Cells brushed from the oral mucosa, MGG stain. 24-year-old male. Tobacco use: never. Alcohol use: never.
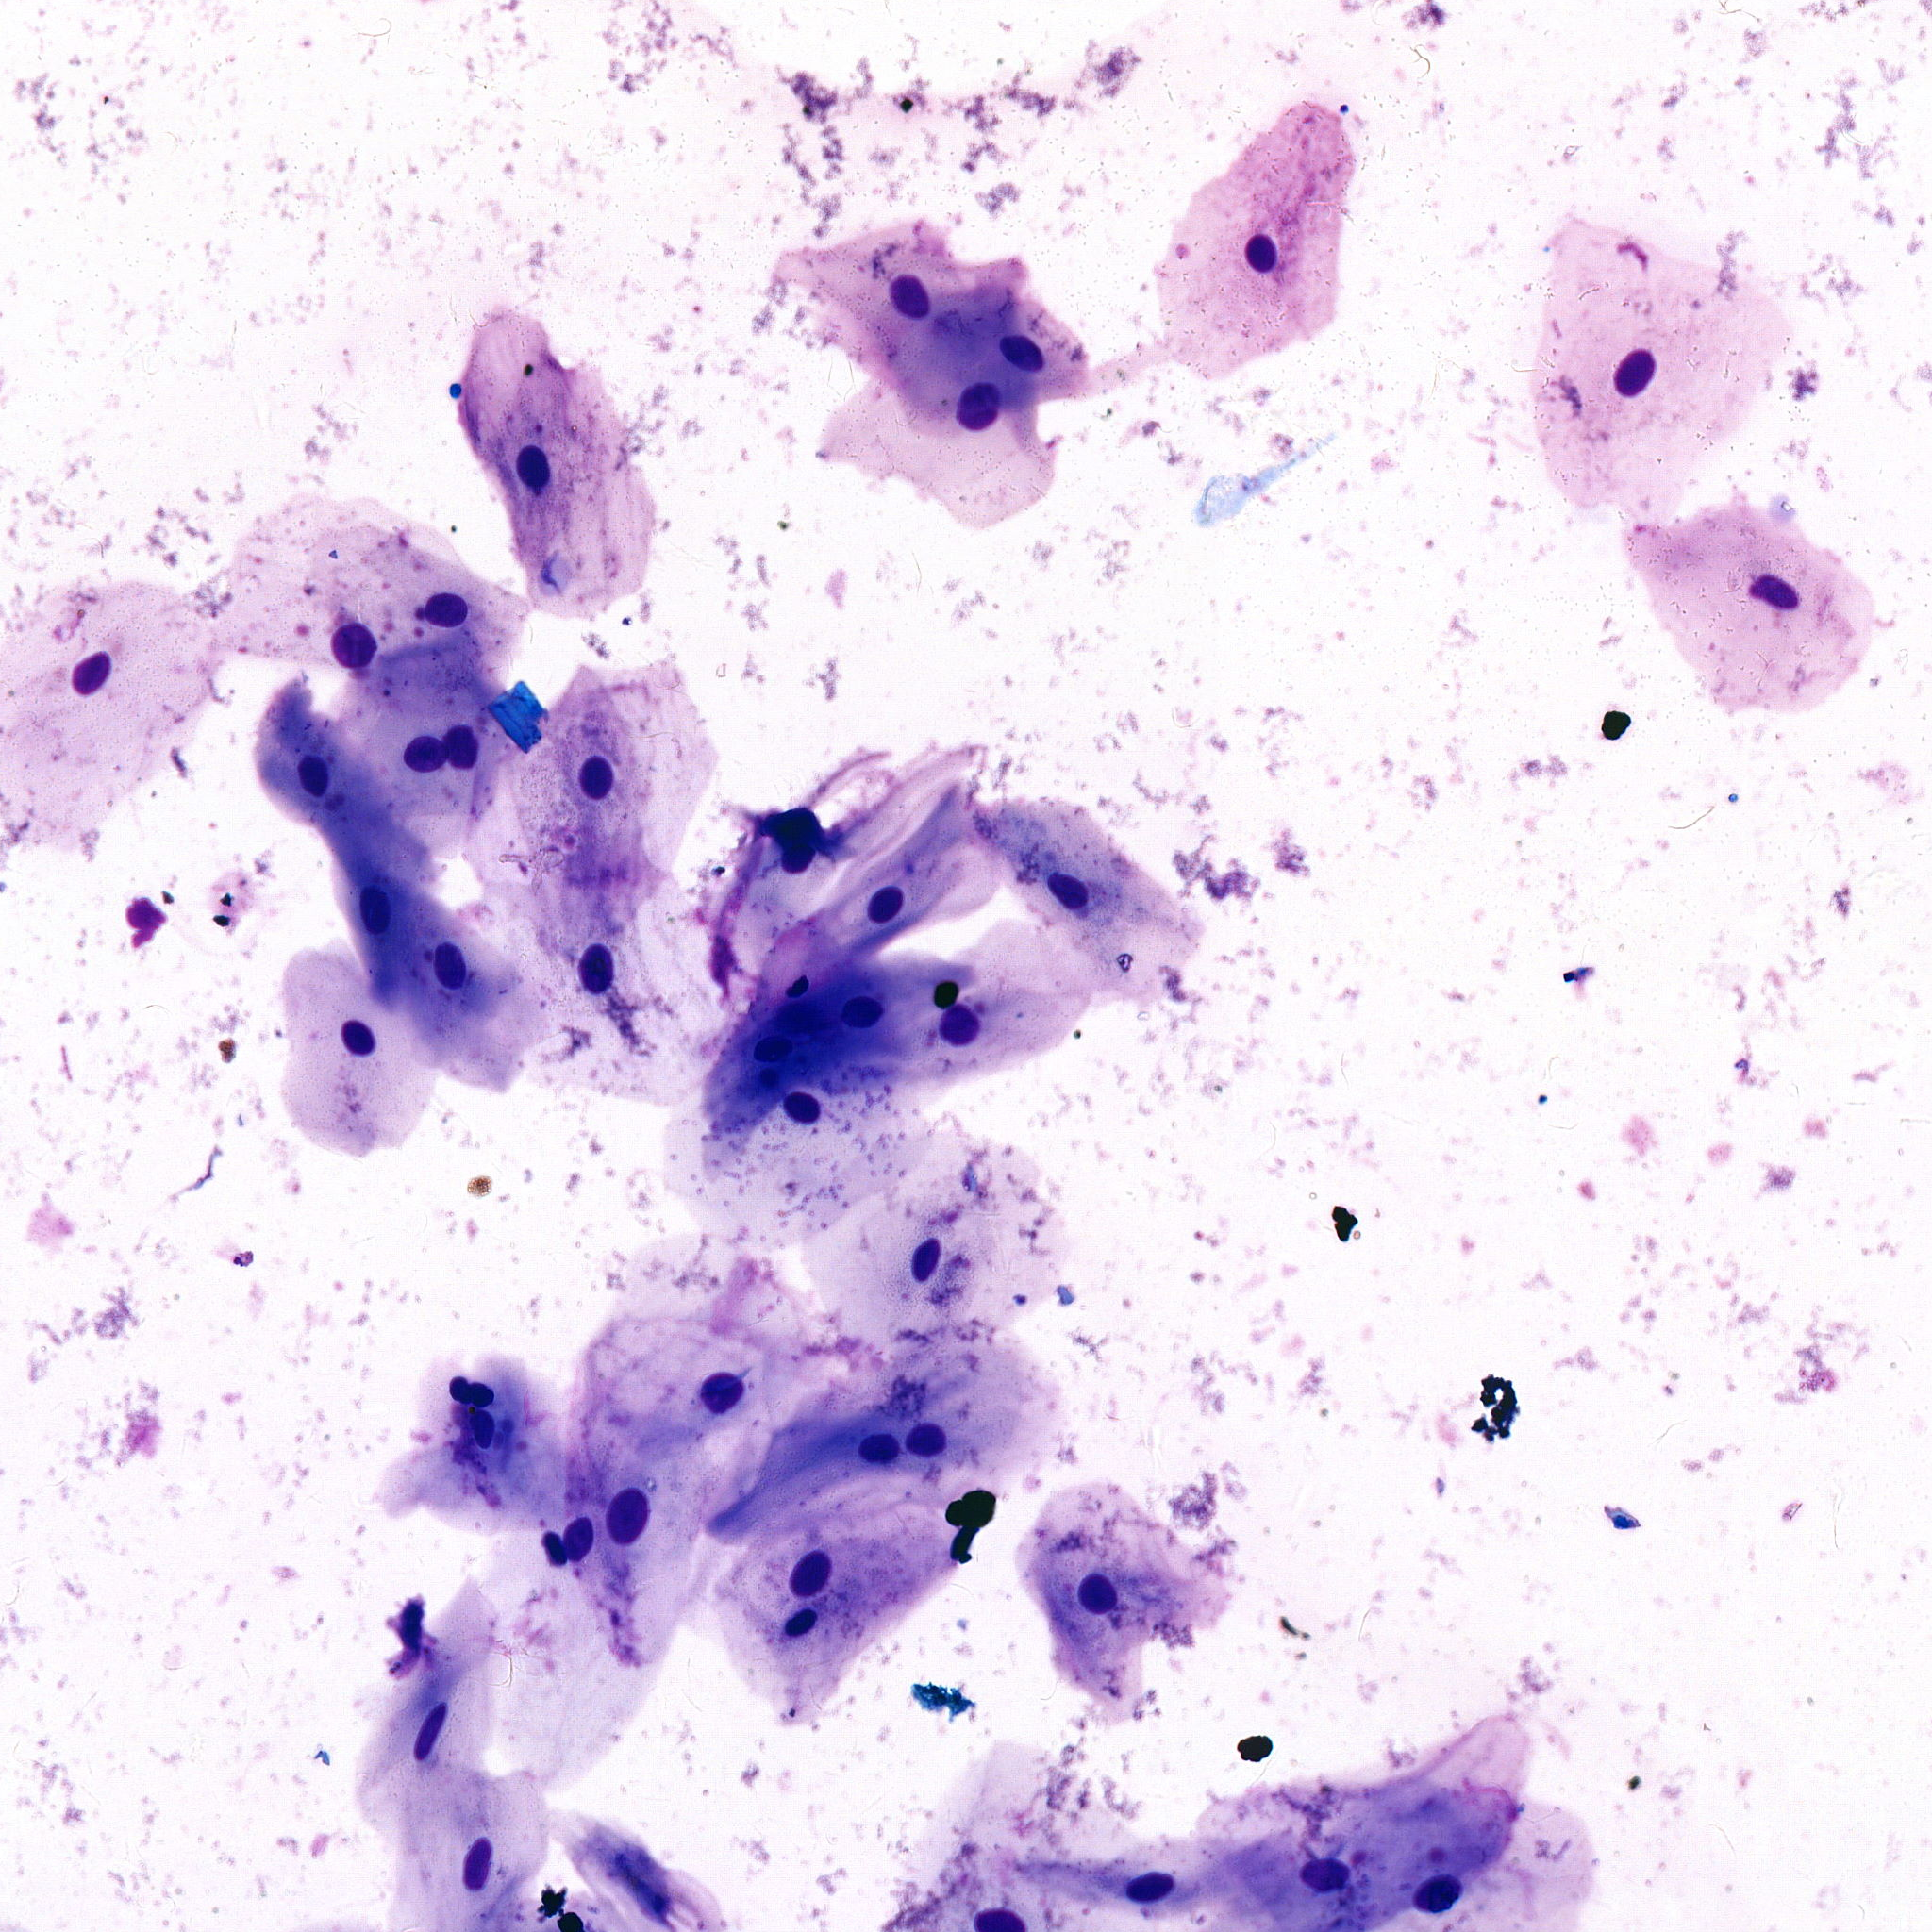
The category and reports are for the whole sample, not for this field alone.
Cytological category of the sample: I of IV, benign squamous cells without atypia.
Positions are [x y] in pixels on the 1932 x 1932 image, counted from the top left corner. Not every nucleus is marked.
Nuclei: [1262 252]; [909 298]; [1022 354]; [1634 374]; [978 408]; [533 467]; [1774 594]; [445 611]; [354 646]; [92 674]; [463 748]; [425 755]; [313 776]; [597 779]; [1068 891]; [885 904]; [375 910]; [450 966]; [596 969]; [959 1026]; [358 1039]; [803 1108]; [925 1259]; [723 1393]; [926 1440]; [879 1447]; [627 1516]; [811 1573]; [1097 1593]; [802 1623]; [431 1732]; [477 1864]; [1324 1875]; [1150 1888]; [1439 1894]; [1000 1920]
Patient's initial cytology report: Normal.
Review of this slide: Normal.